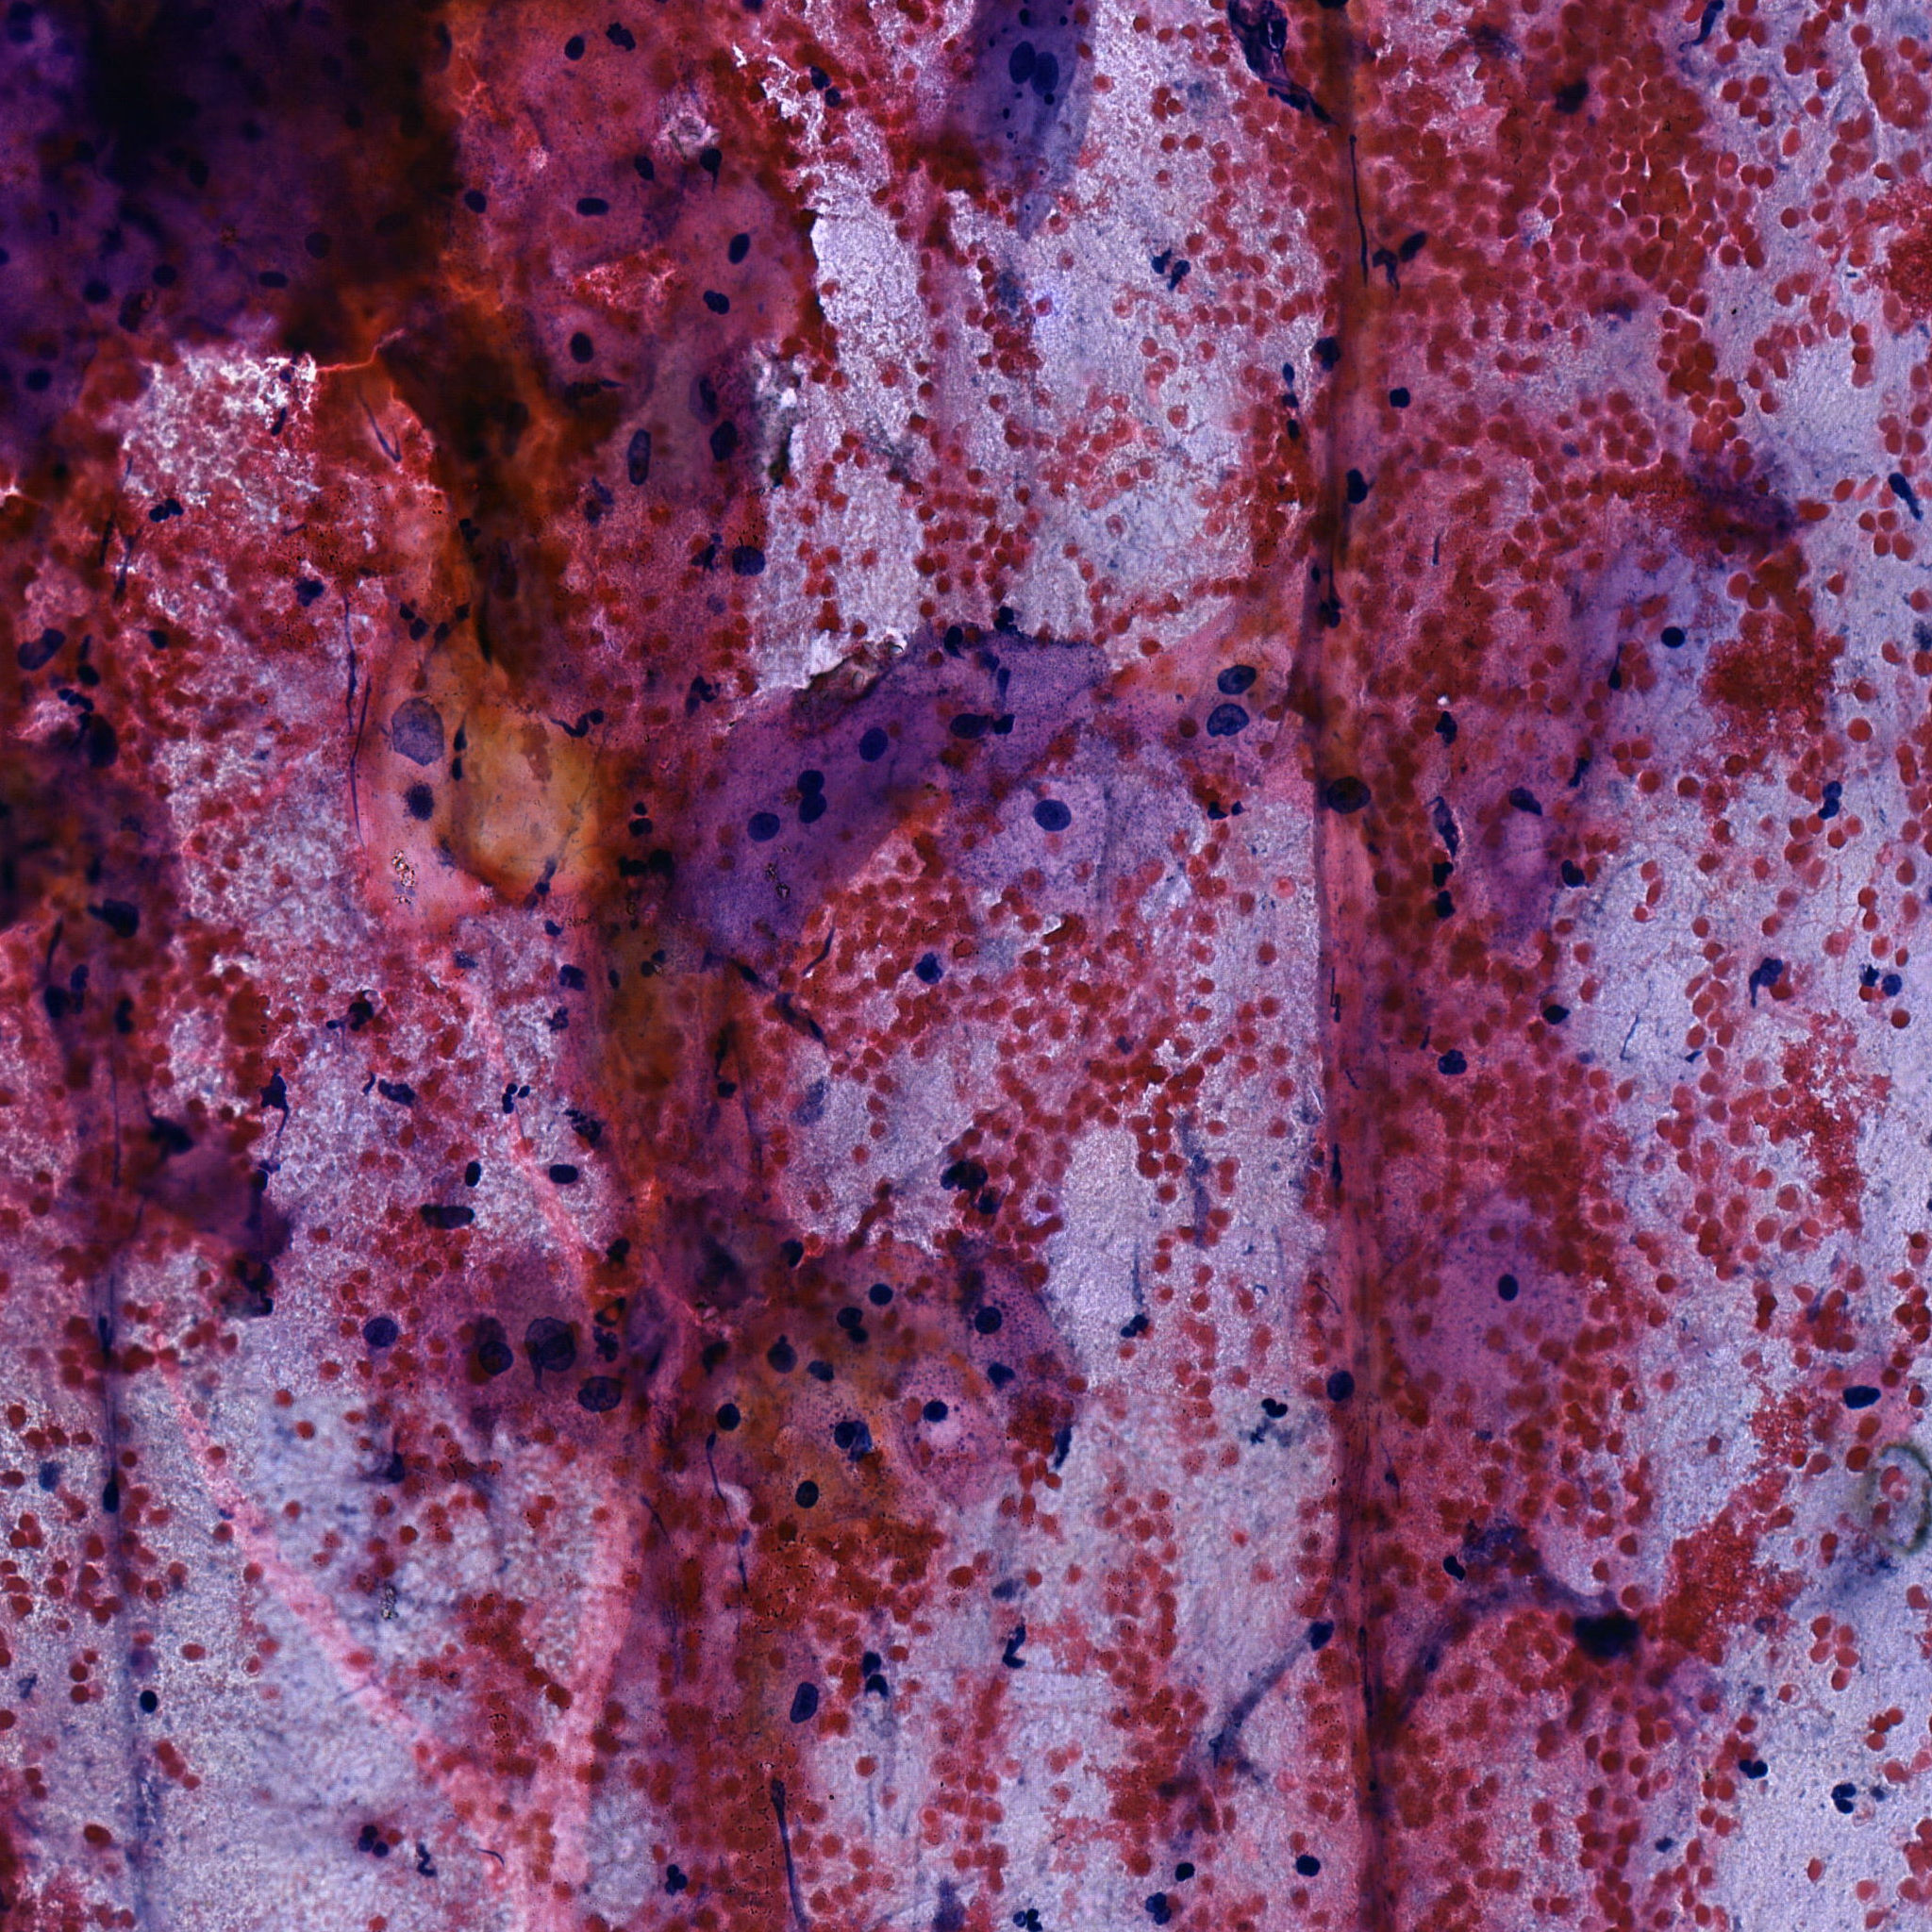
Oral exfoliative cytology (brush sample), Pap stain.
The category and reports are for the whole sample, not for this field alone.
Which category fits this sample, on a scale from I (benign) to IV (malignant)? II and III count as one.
Category I: normal or benign squamous epithelial cells, no cytological atypia.
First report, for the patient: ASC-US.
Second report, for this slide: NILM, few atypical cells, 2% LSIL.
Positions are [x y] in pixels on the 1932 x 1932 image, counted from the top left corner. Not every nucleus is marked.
Nuclei: [318 16]; [575 47]; [1023 62]; [332 67]; [1044 74]; [644 168]; [199 175]; [475 201]; [592 206]; [318 245]; [739 248]; [165 275]; [274 279]; [95 293]; [716 302]; [582 347]; [36 380]; [724 440]; [639 458]; [748 559]; [1237 681]; [1229 720]; [971 725]; [873 745]; [811 781]; [1348 795]; [419 801]; [813 809]; [1052 815]; [763 825]; [1507 1287]; [880 1294]; [850 1316]; [988 1320]; [381 1332]; [550 1340]; [781 1354]; [495 1357]; [820 1371]; [1001 1374]; [600 1394]; [935 1411]; [728 1416]; [845 1435]; [807 1494]; [804 1702]